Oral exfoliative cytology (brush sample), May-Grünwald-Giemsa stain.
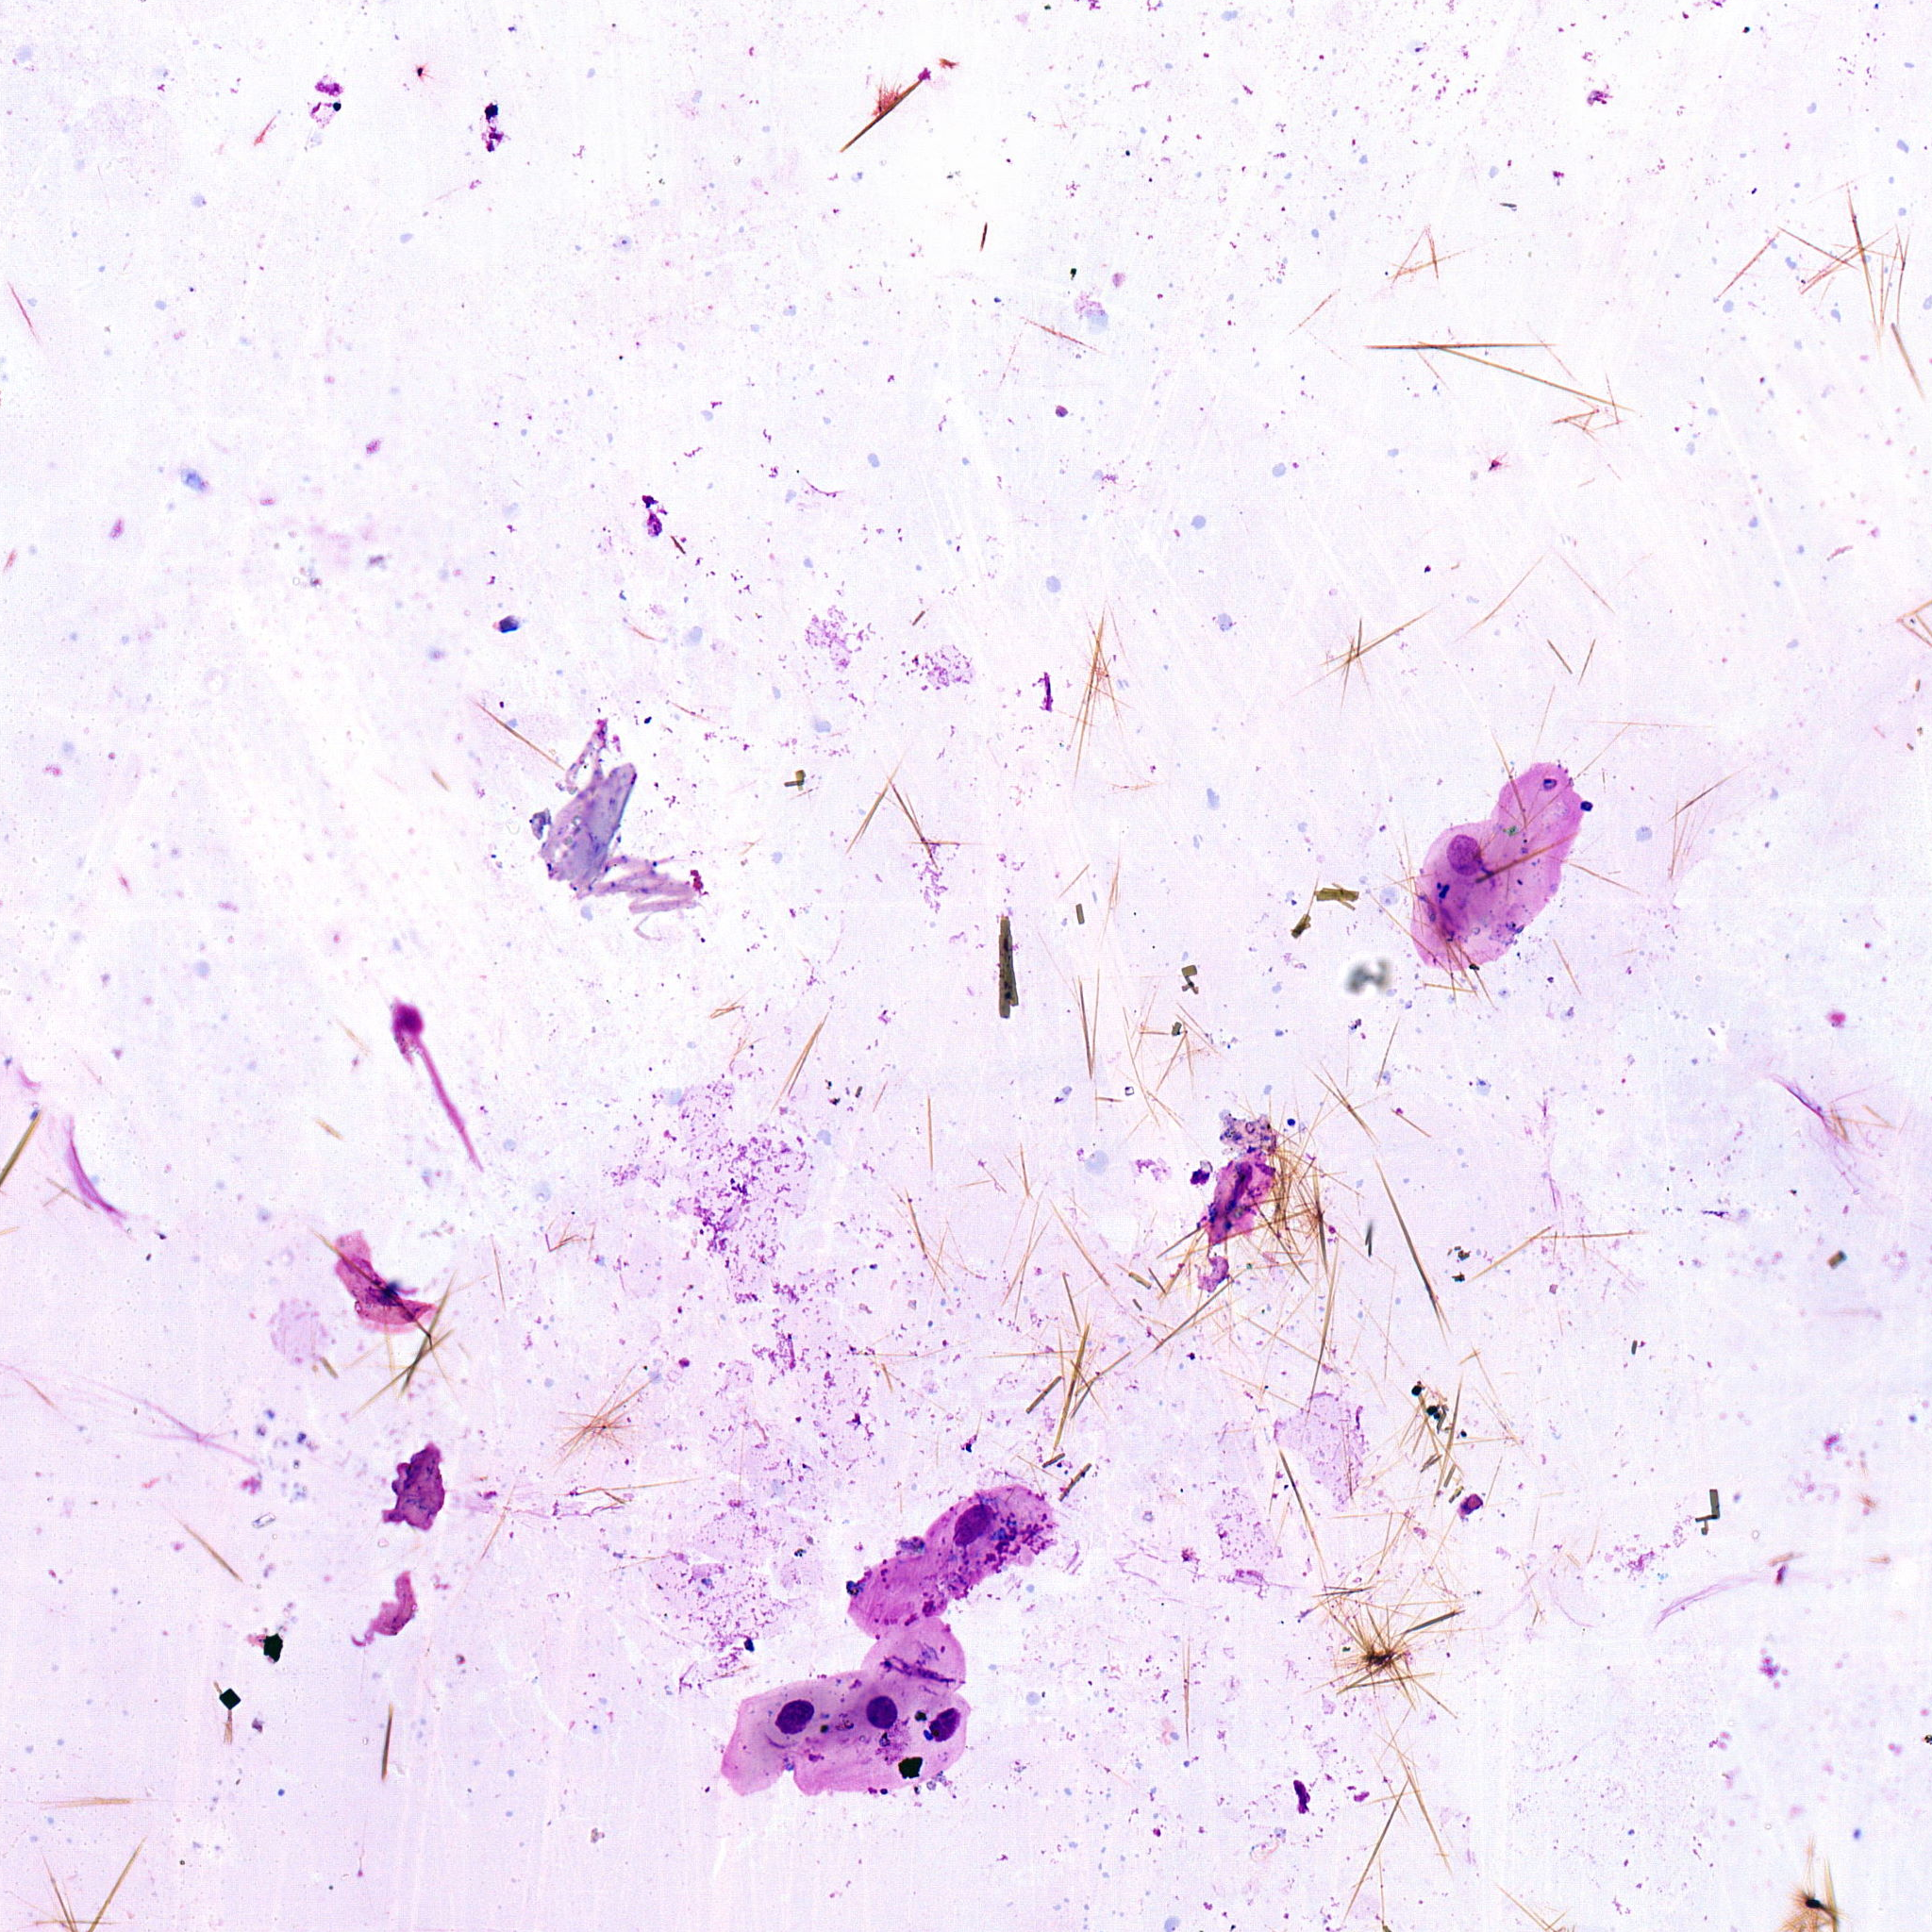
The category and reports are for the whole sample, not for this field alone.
Sample category I (scale I to IV): benign squamous cells without atypia.
Original report on the patient: Normal.
Later read of this slide: NILM.
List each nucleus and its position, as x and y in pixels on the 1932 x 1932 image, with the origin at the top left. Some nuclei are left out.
Nuclei: x=1466, y=855; x=974, y=1525; x=881, y=1712; x=795, y=1718; x=945, y=1725